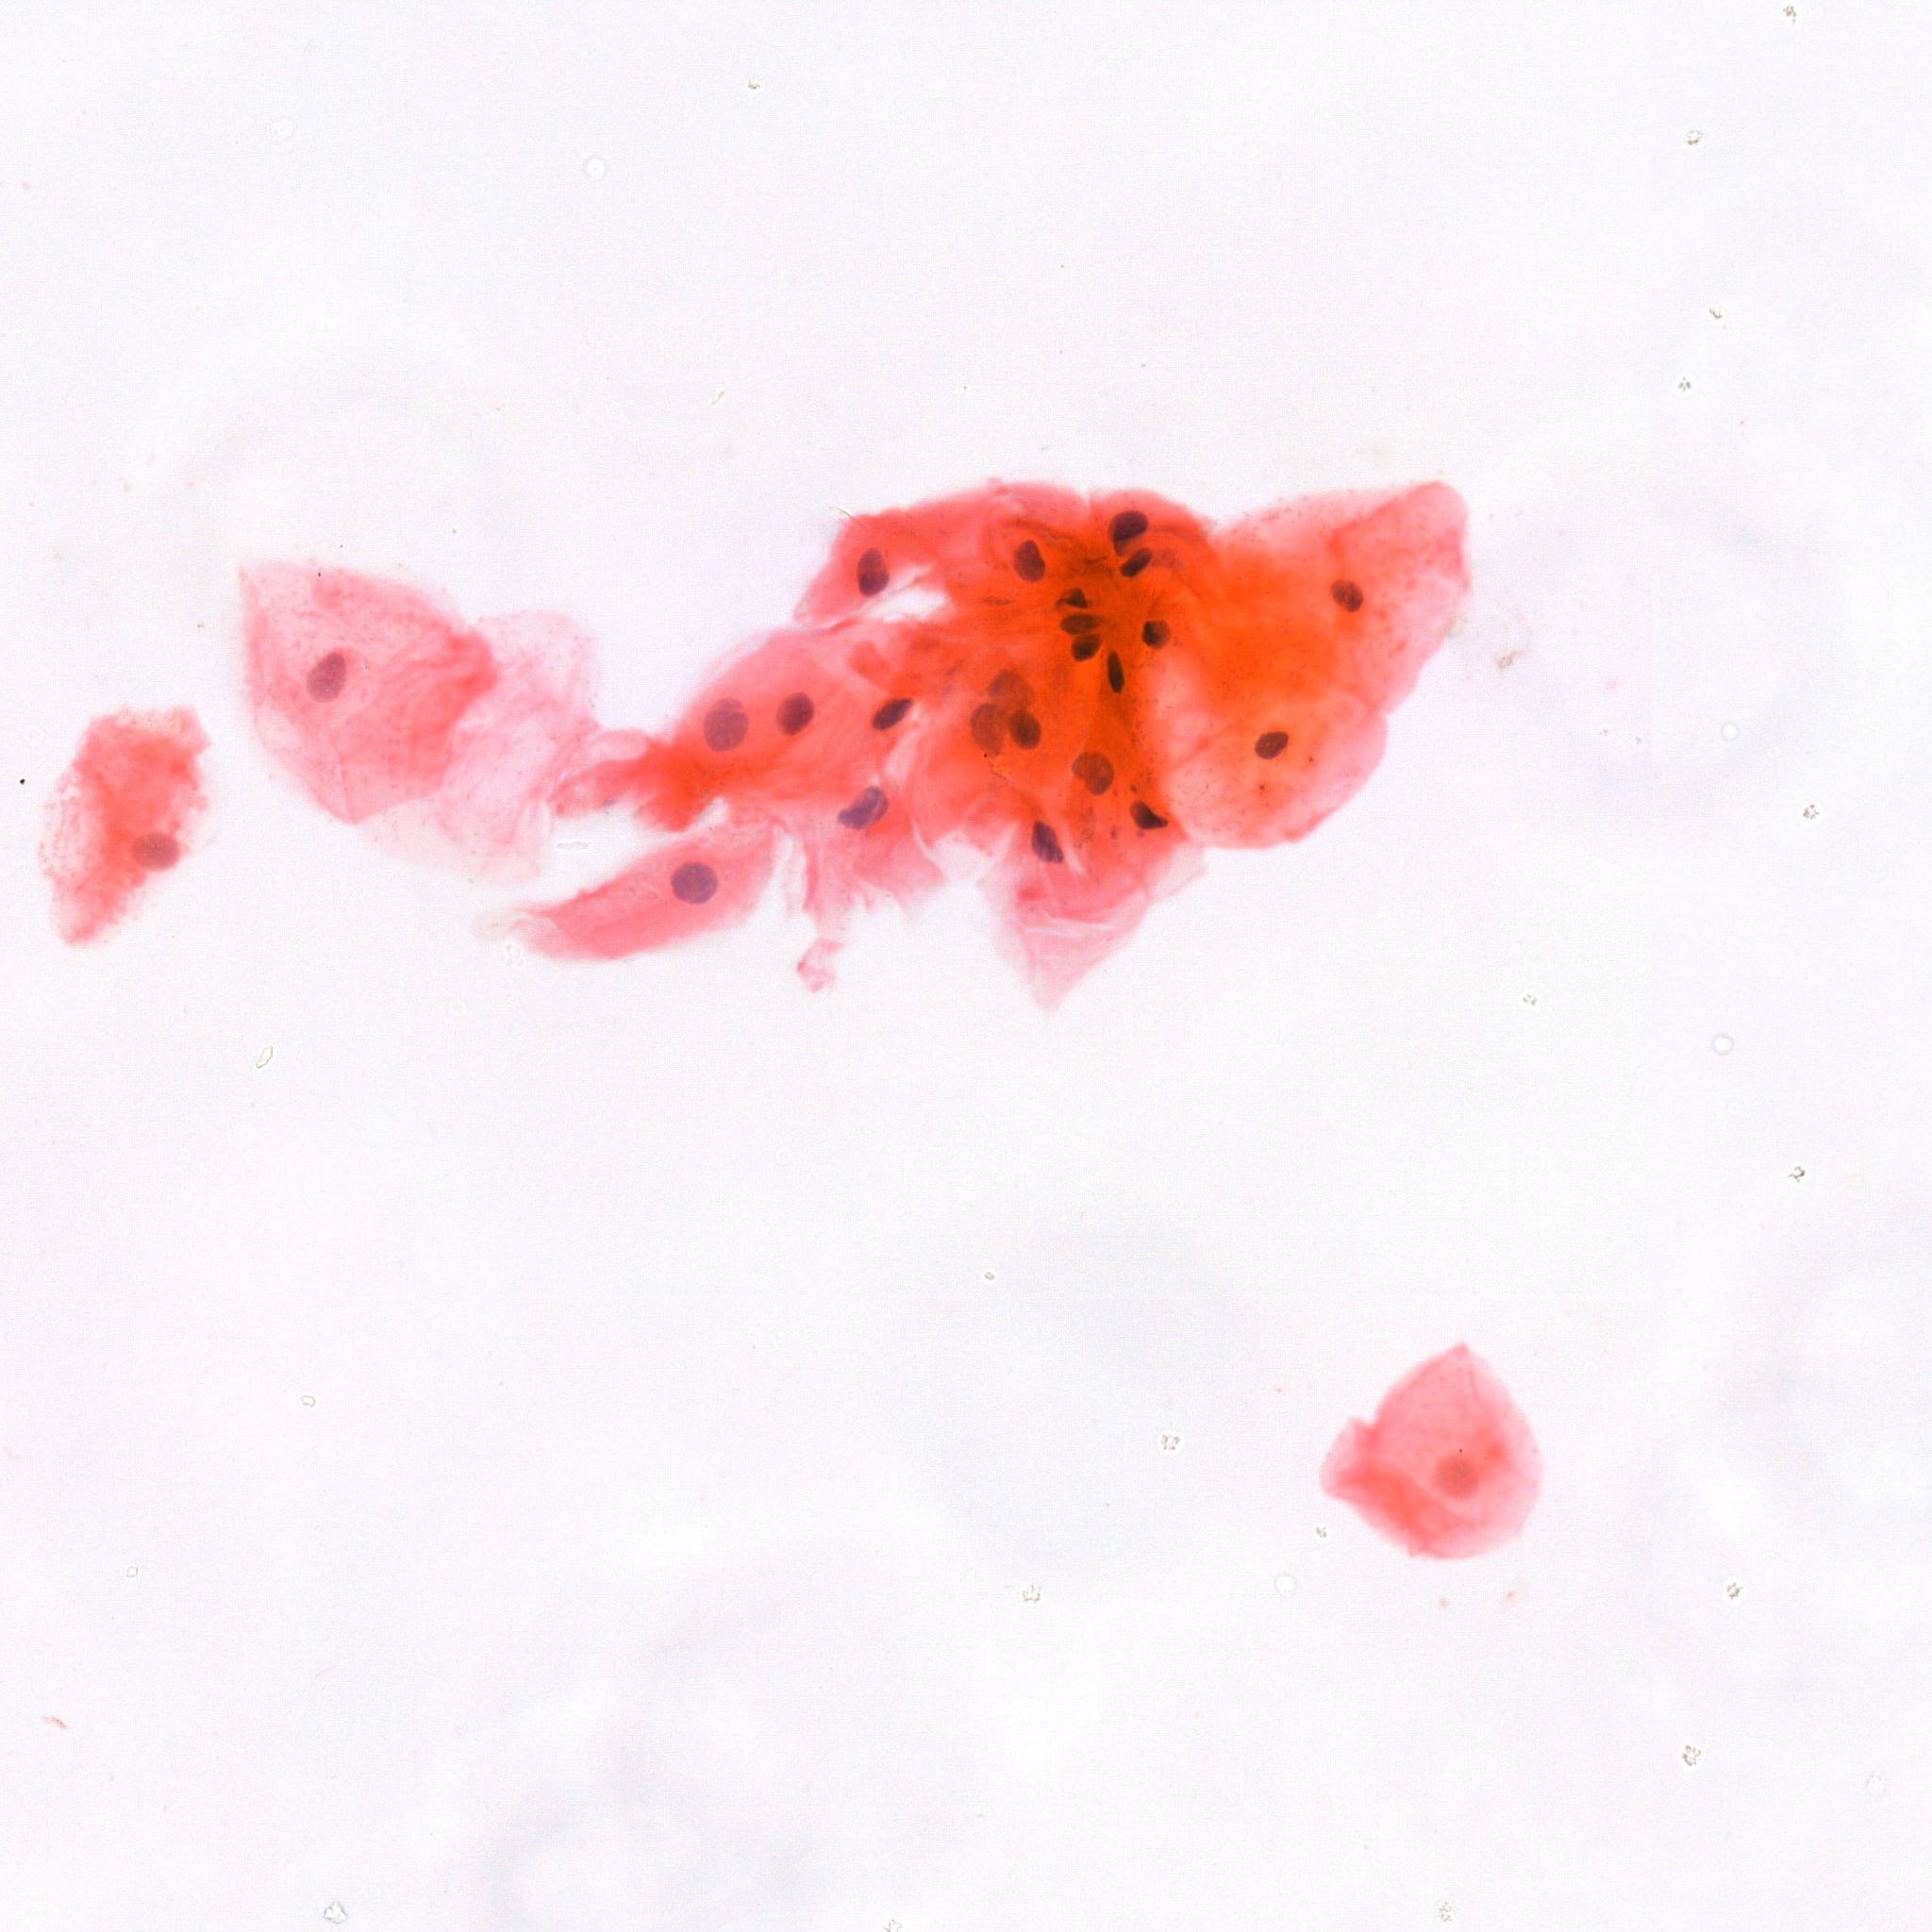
Cells brushed from the oral mucosa, Papanicolaou stain.
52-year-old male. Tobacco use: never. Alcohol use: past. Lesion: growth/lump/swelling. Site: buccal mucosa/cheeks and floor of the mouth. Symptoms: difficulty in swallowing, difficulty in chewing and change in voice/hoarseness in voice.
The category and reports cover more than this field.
The sample was graded category I on a scale from I to IV: normal or benign squamous epithelial cells, no cytological atypia.
First report, for the patient: Normal.
Second report, for this slide: Normal.
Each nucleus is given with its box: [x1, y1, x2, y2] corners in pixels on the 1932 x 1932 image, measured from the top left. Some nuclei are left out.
Nuclei: [1012, 539, 1045, 583]; [857, 546, 892, 598]; [1327, 579, 1363, 613]; [1143, 620, 1170, 648]; [304, 653, 346, 703]; [989, 666, 1036, 708]; [872, 696, 913, 731]; [775, 691, 814, 738]; [704, 699, 750, 755]; [970, 701, 1007, 758]; [1009, 708, 1042, 752]; [1256, 730, 1290, 761]; [1070, 749, 1115, 796]; [834, 785, 890, 830]; [1129, 798, 1169, 832]; [1030, 819, 1066, 864]; [670, 858, 719, 904]; [1435, 1457, 1479, 1500]